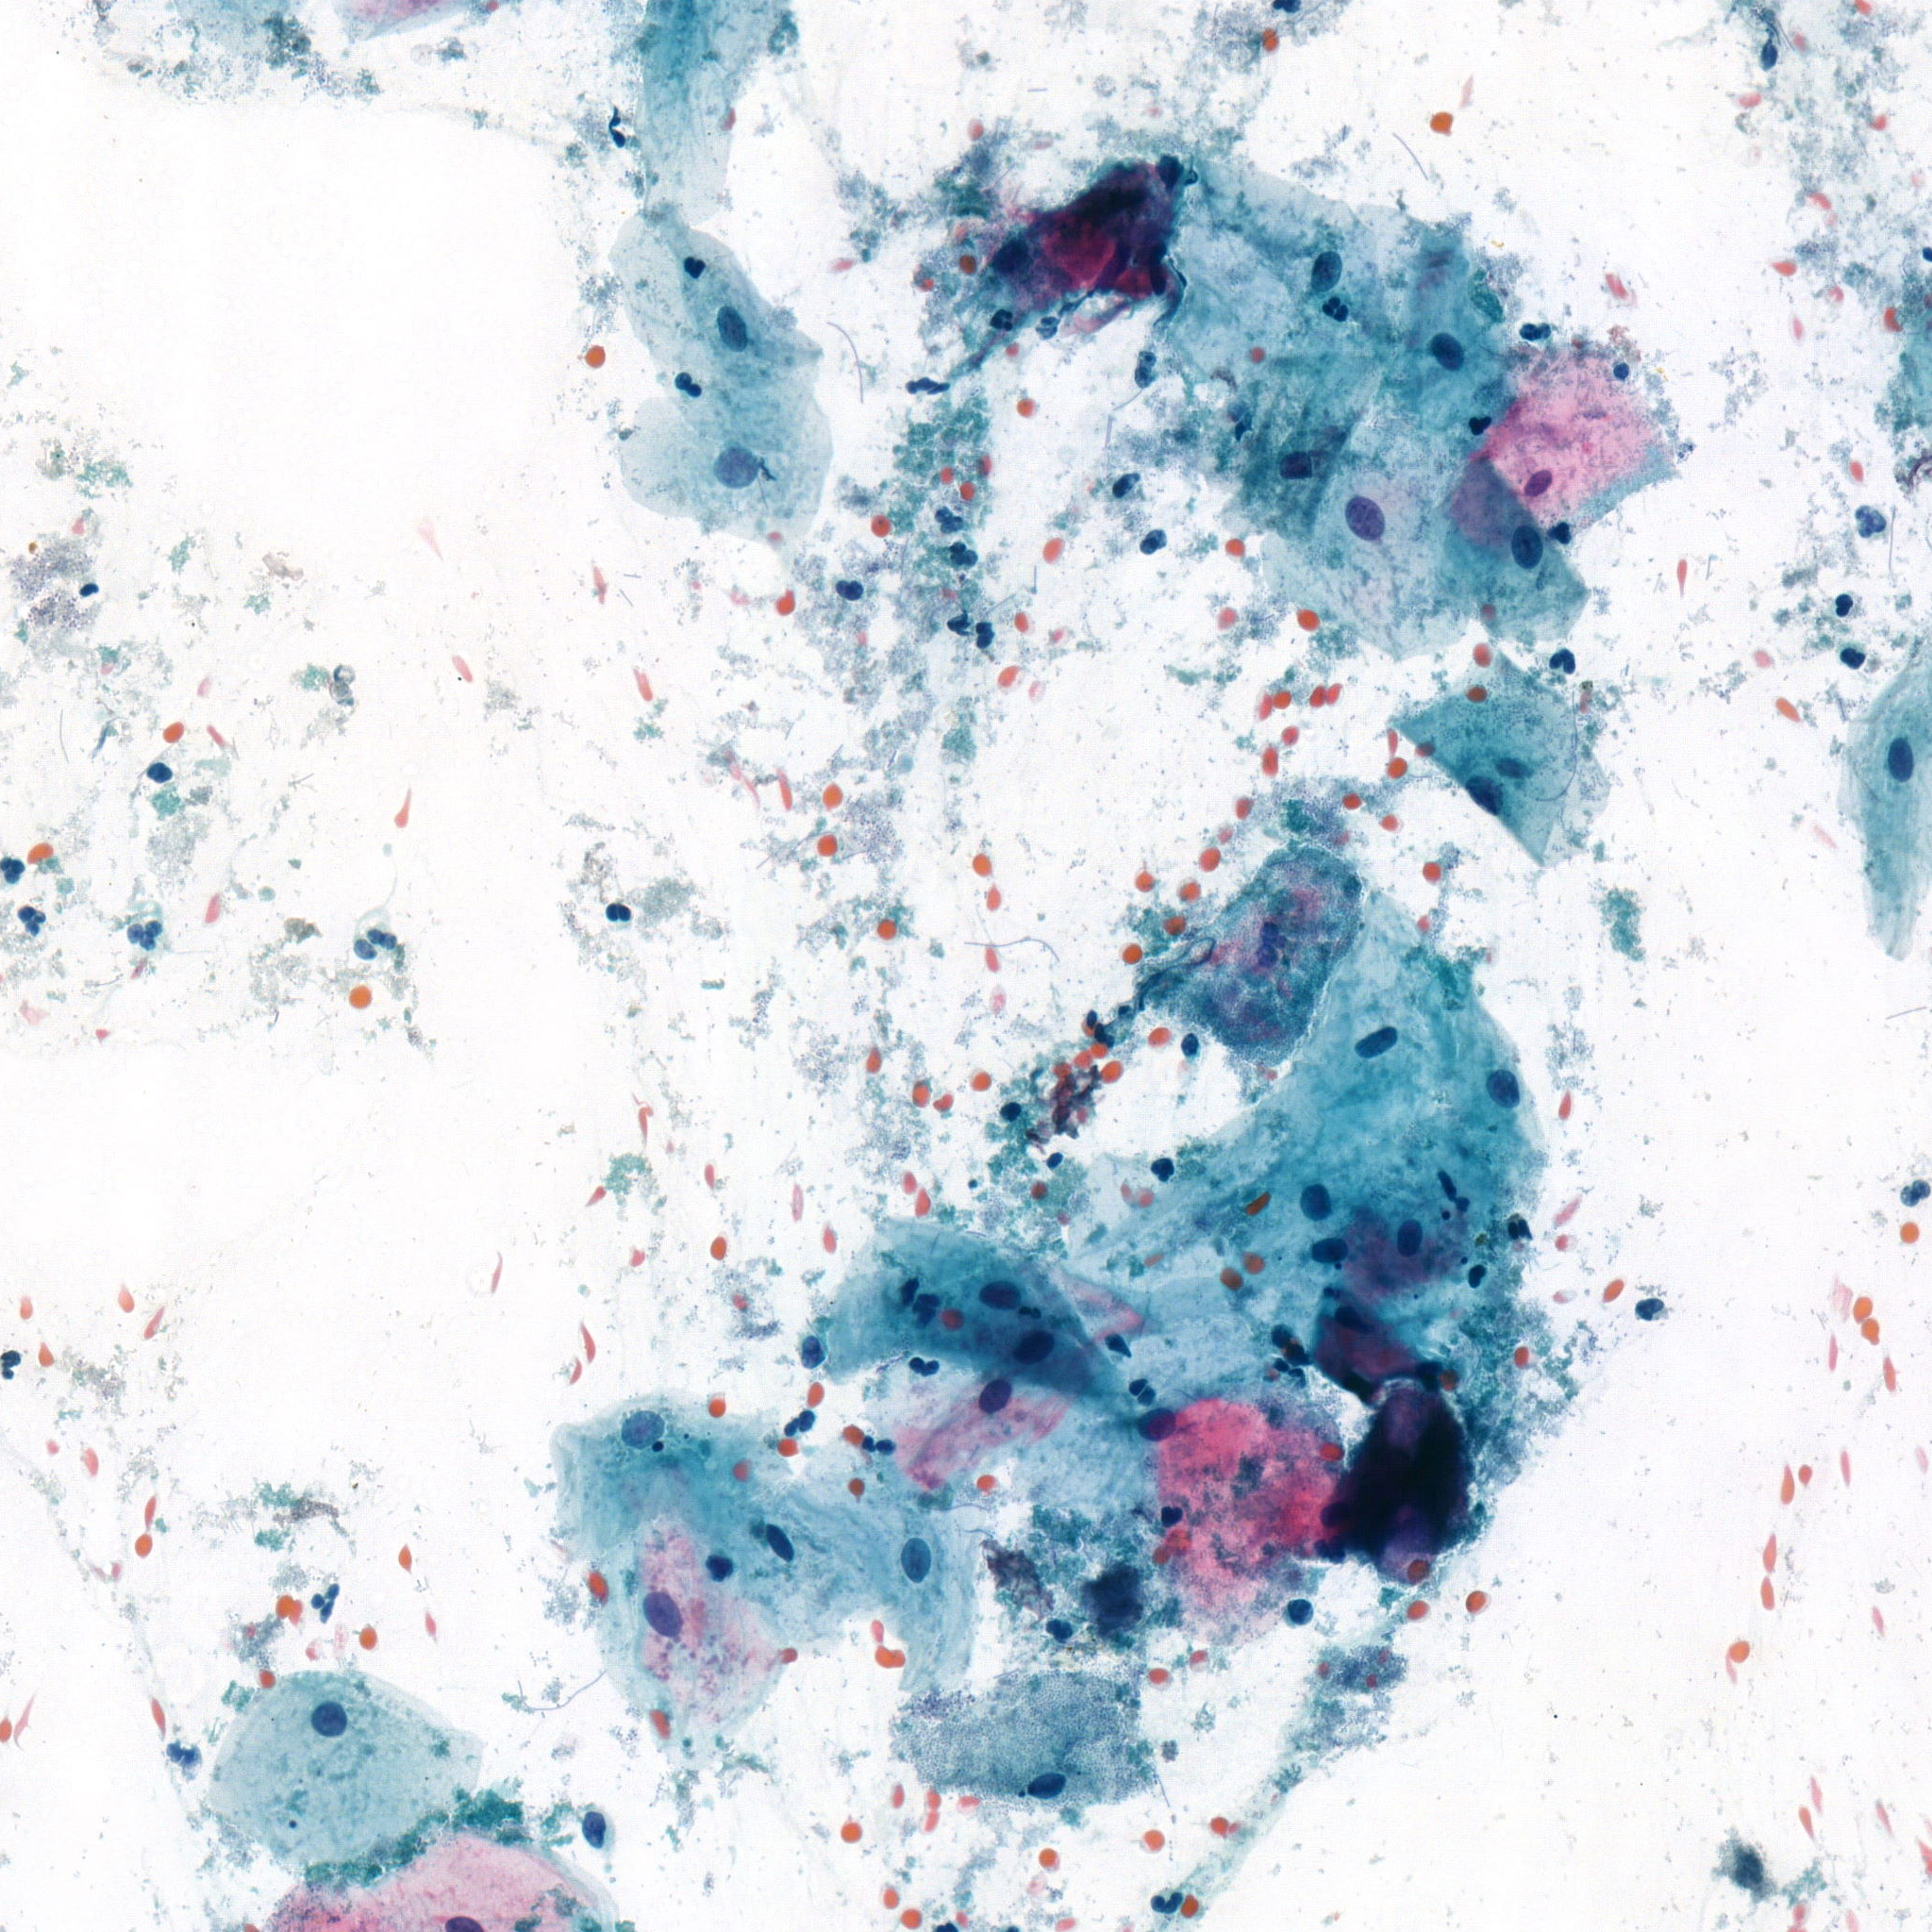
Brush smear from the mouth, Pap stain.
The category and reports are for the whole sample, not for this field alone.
The sample was graded category II or III on a scale from I to IV: changes from mild to suspicious, short of a definite malignant diagnosis.
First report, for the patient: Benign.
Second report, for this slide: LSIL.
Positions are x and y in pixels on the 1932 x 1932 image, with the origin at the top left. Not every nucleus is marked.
Nuclei: x=1010, y=259; x=1325, y=270; x=732, y=328; x=1446, y=350; x=1294, y=464; x=737, y=467; x=1536, y=483; x=1365, y=517; x=1527, y=545; x=1900, y=758; x=1483, y=795; x=1269, y=933; x=1267, y=957; x=1375, y=1042; x=1502, y=1088; x=1315, y=1201; x=1408, y=1237; x=1328, y=1250; x=908, y=1291; x=999, y=1295; x=924, y=1309; x=1282, y=1335; x=1033, y=1346; x=994, y=1396; x=1156, y=1424; x=642, y=1431; x=777, y=1542; x=916, y=1559; x=719, y=1567; x=1299, y=1611; x=662, y=1616; x=1058, y=1630; x=328, y=1718; x=1046, y=1785; x=463, y=1924